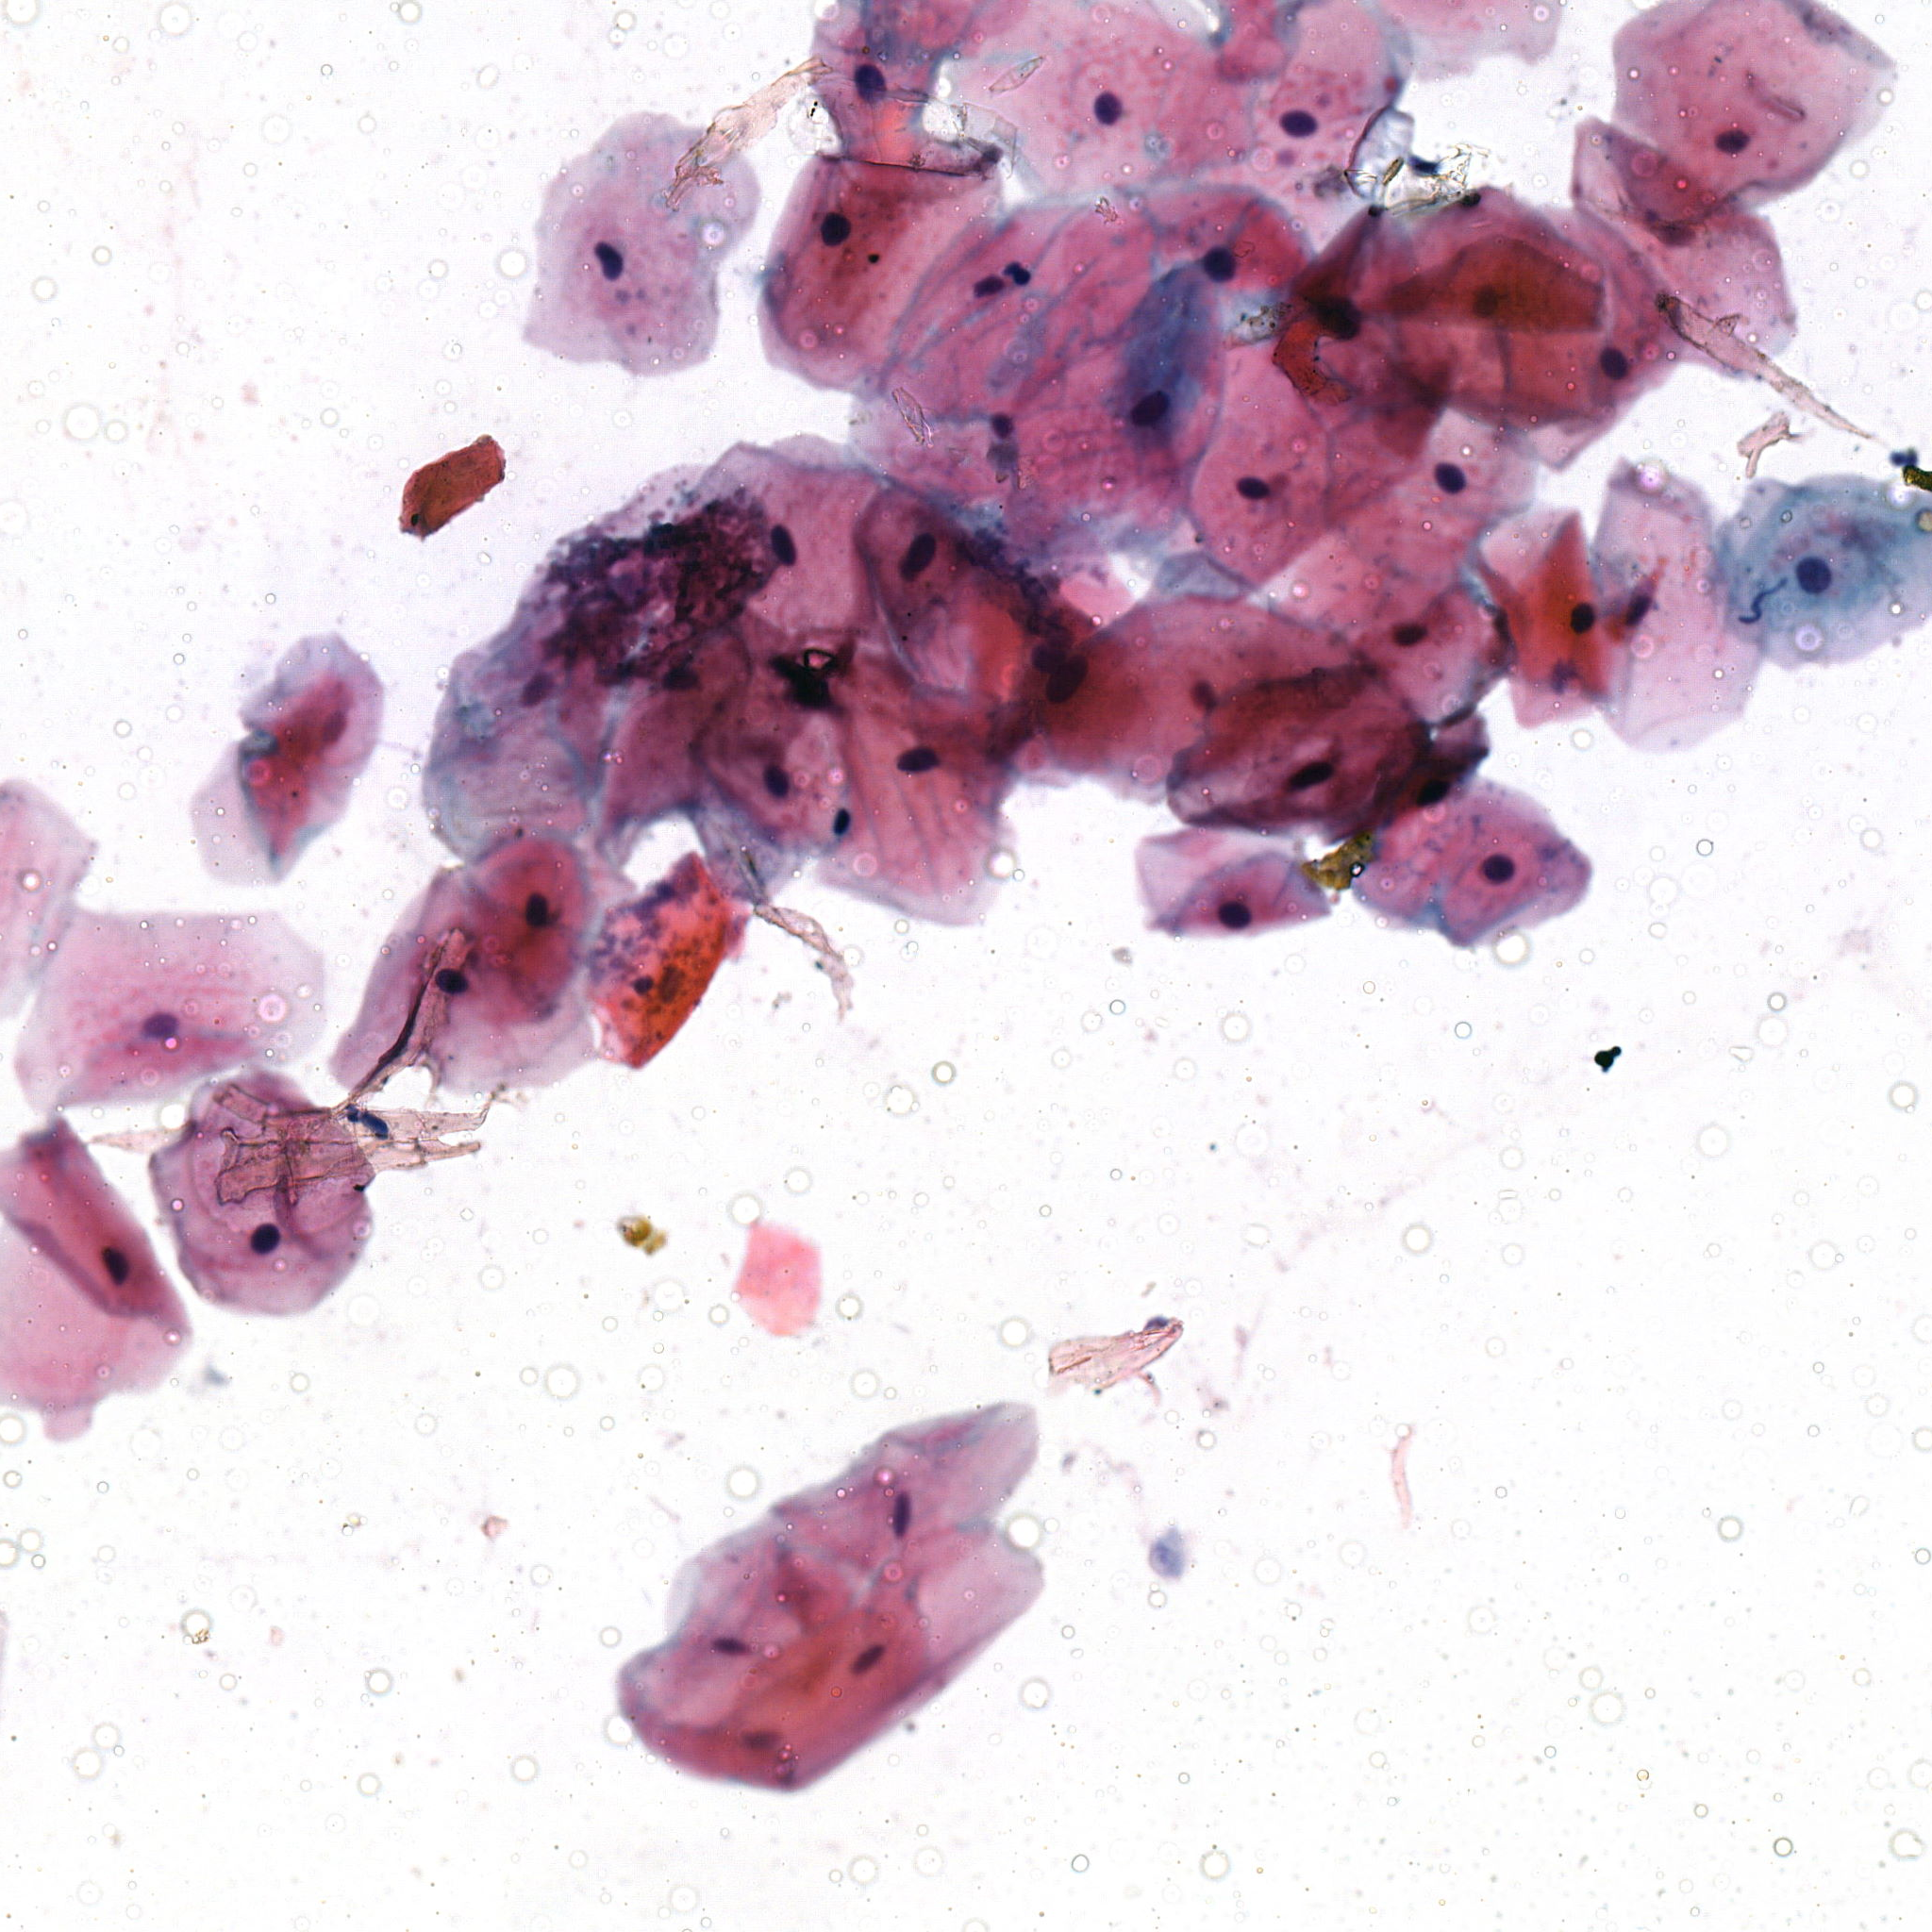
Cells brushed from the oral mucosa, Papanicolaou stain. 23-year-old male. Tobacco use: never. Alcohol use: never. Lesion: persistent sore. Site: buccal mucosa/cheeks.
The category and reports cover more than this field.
The sample was graded category I on a scale from I to IV: normal or benign squamous epithelial cells, no cytological atypia.
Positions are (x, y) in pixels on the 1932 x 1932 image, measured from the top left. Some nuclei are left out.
Nuclei: (870, 84); (1107, 108); (1298, 124); (1732, 141); (835, 230); (1674, 234); (608, 261); (1220, 265); (989, 286); (1485, 302); (1339, 318); (1614, 363); (1150, 408); (1001, 425); (1450, 478); (1253, 487); (783, 545); (917, 557); (1813, 575); (1583, 618); (1410, 636); (680, 679); (537, 689); (1204, 697); (918, 758); (1311, 775); (775, 781); (1432, 794); (1499, 869); (538, 911); (1235, 915); (451, 982); (161, 1025); (265, 1239); (117, 1266)
First report, for the patient: Normal.
Second report, for this slide: NILM.